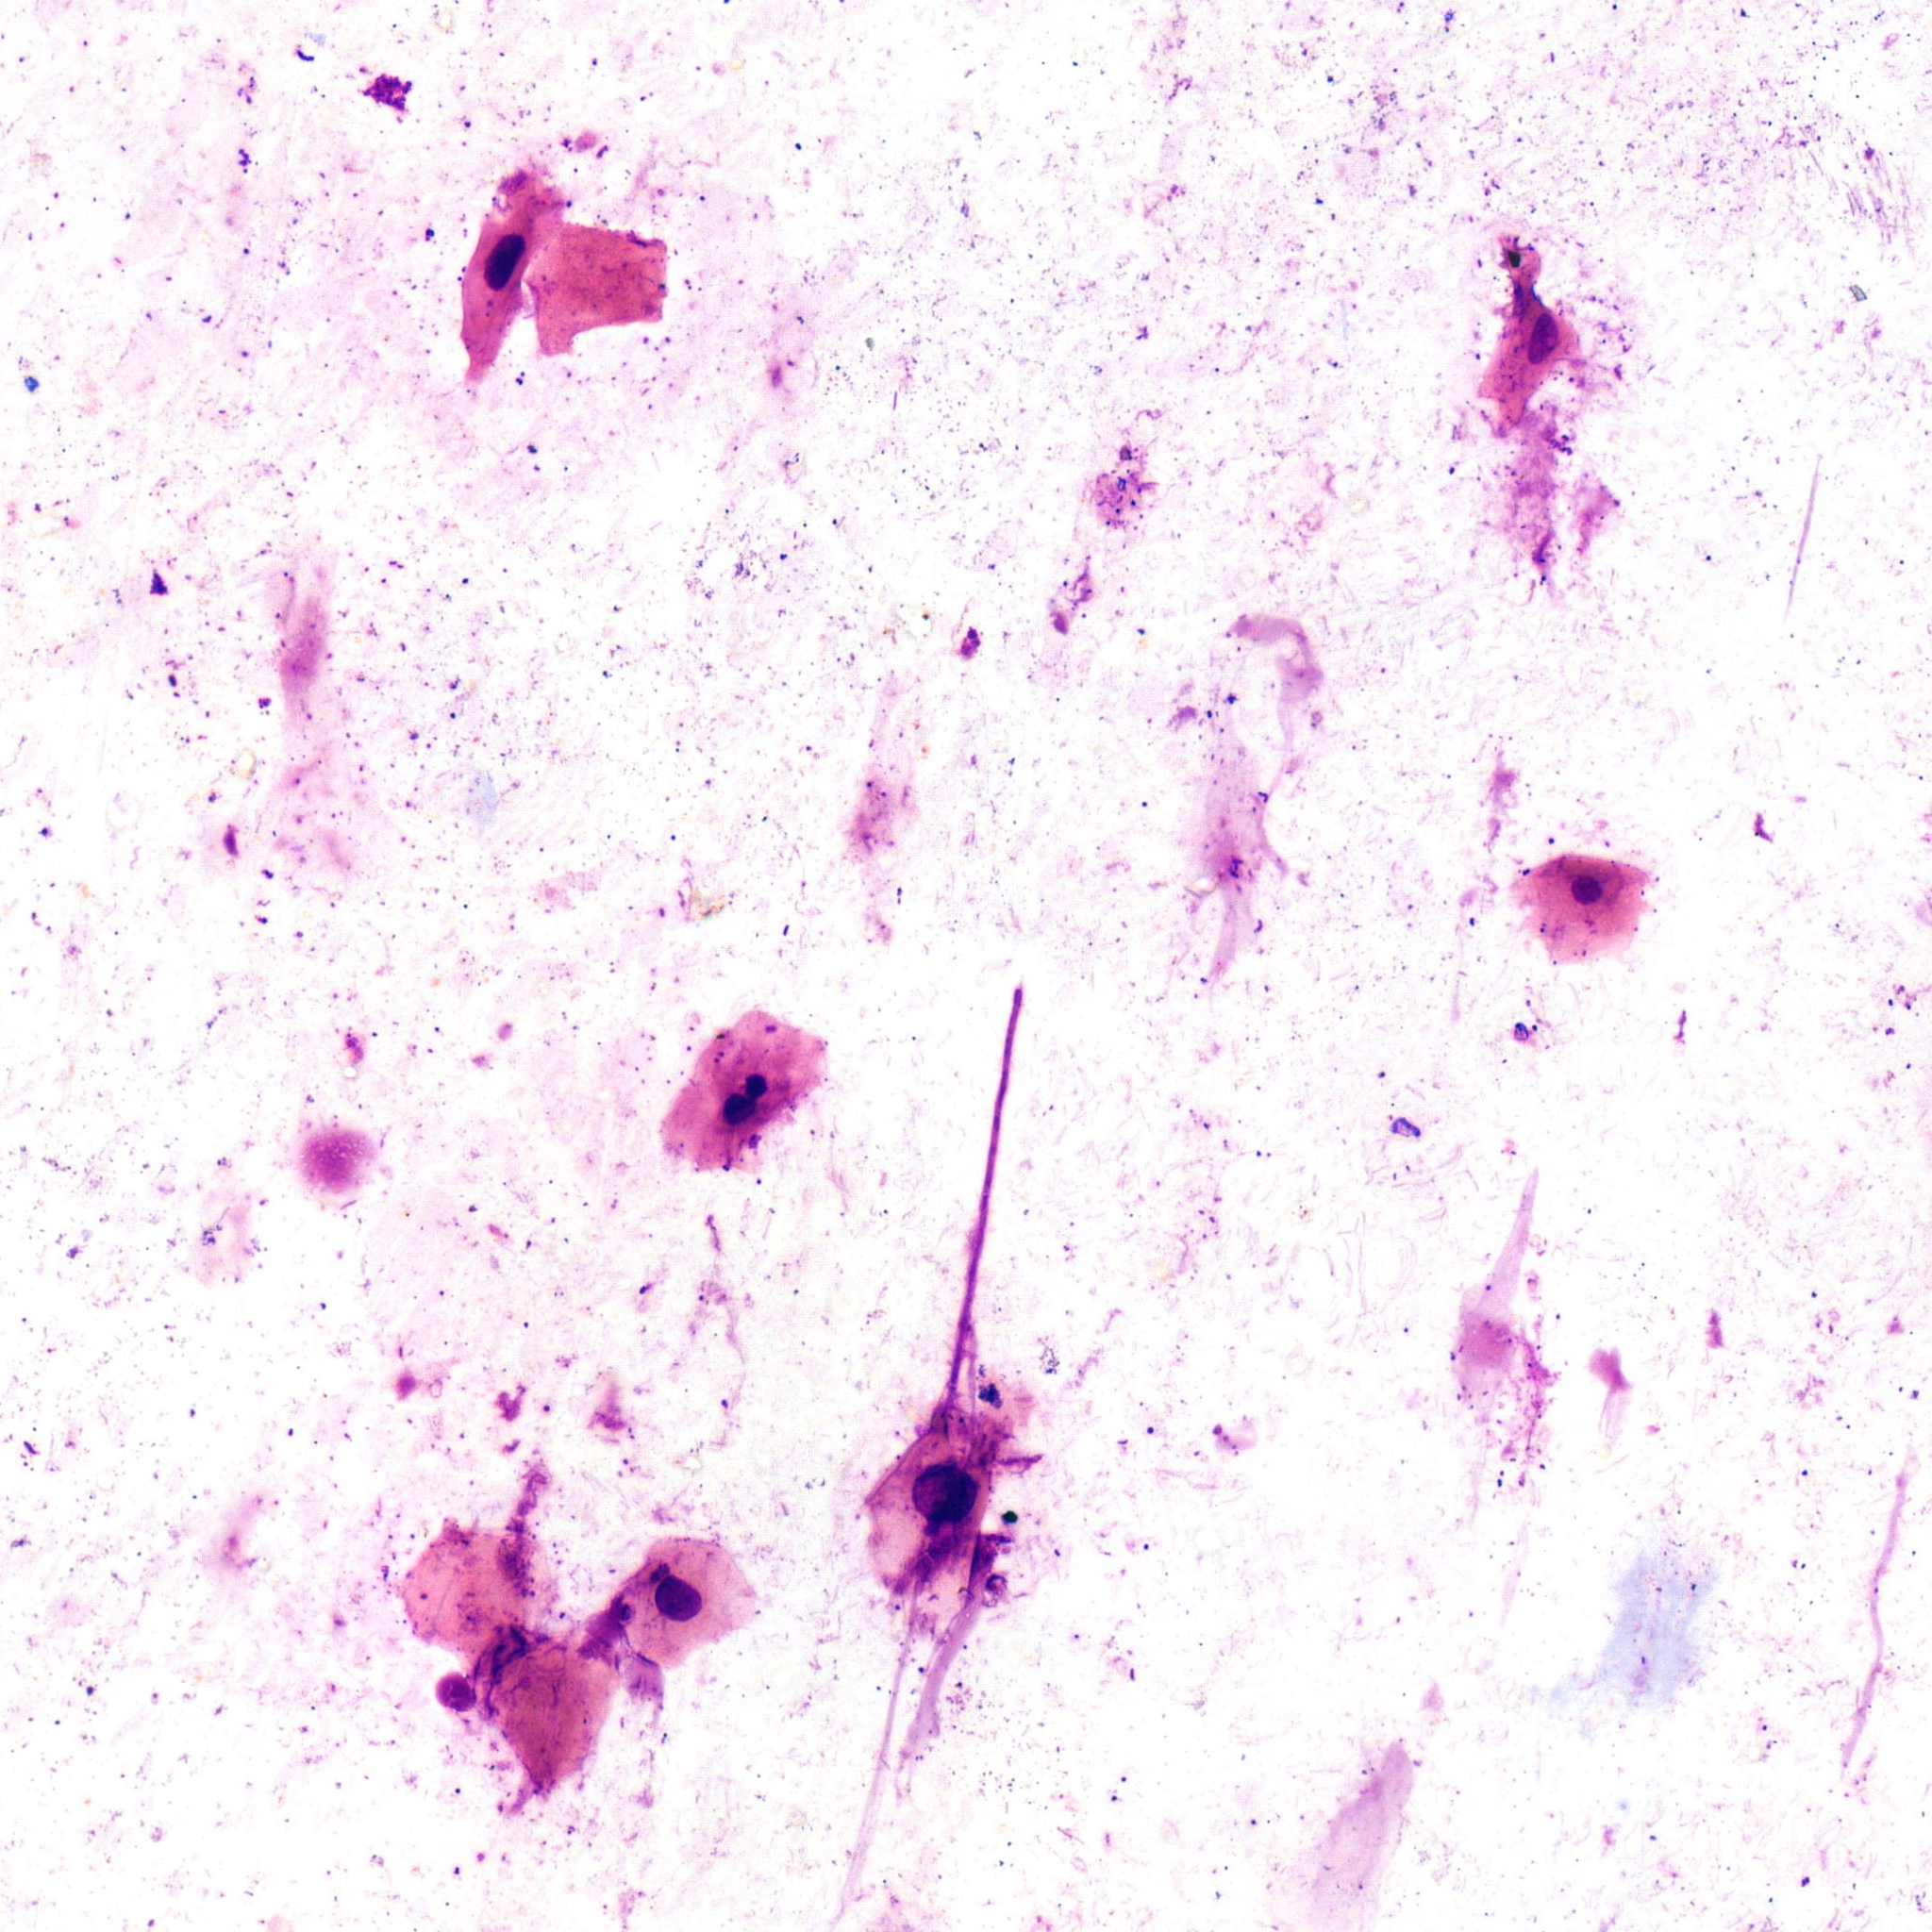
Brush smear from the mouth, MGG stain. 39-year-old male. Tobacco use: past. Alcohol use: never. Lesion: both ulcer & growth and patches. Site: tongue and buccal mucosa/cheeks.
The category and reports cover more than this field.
Cytological category of the sample: IV of IV, malignant cells.
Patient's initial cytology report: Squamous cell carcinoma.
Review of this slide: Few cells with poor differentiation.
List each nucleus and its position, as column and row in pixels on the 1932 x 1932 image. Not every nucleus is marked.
Nuclei: column 505, row 261; column 1544, row 334; column 1586, row 890; column 741, row 1109; column 944, row 1494; column 678, row 1598